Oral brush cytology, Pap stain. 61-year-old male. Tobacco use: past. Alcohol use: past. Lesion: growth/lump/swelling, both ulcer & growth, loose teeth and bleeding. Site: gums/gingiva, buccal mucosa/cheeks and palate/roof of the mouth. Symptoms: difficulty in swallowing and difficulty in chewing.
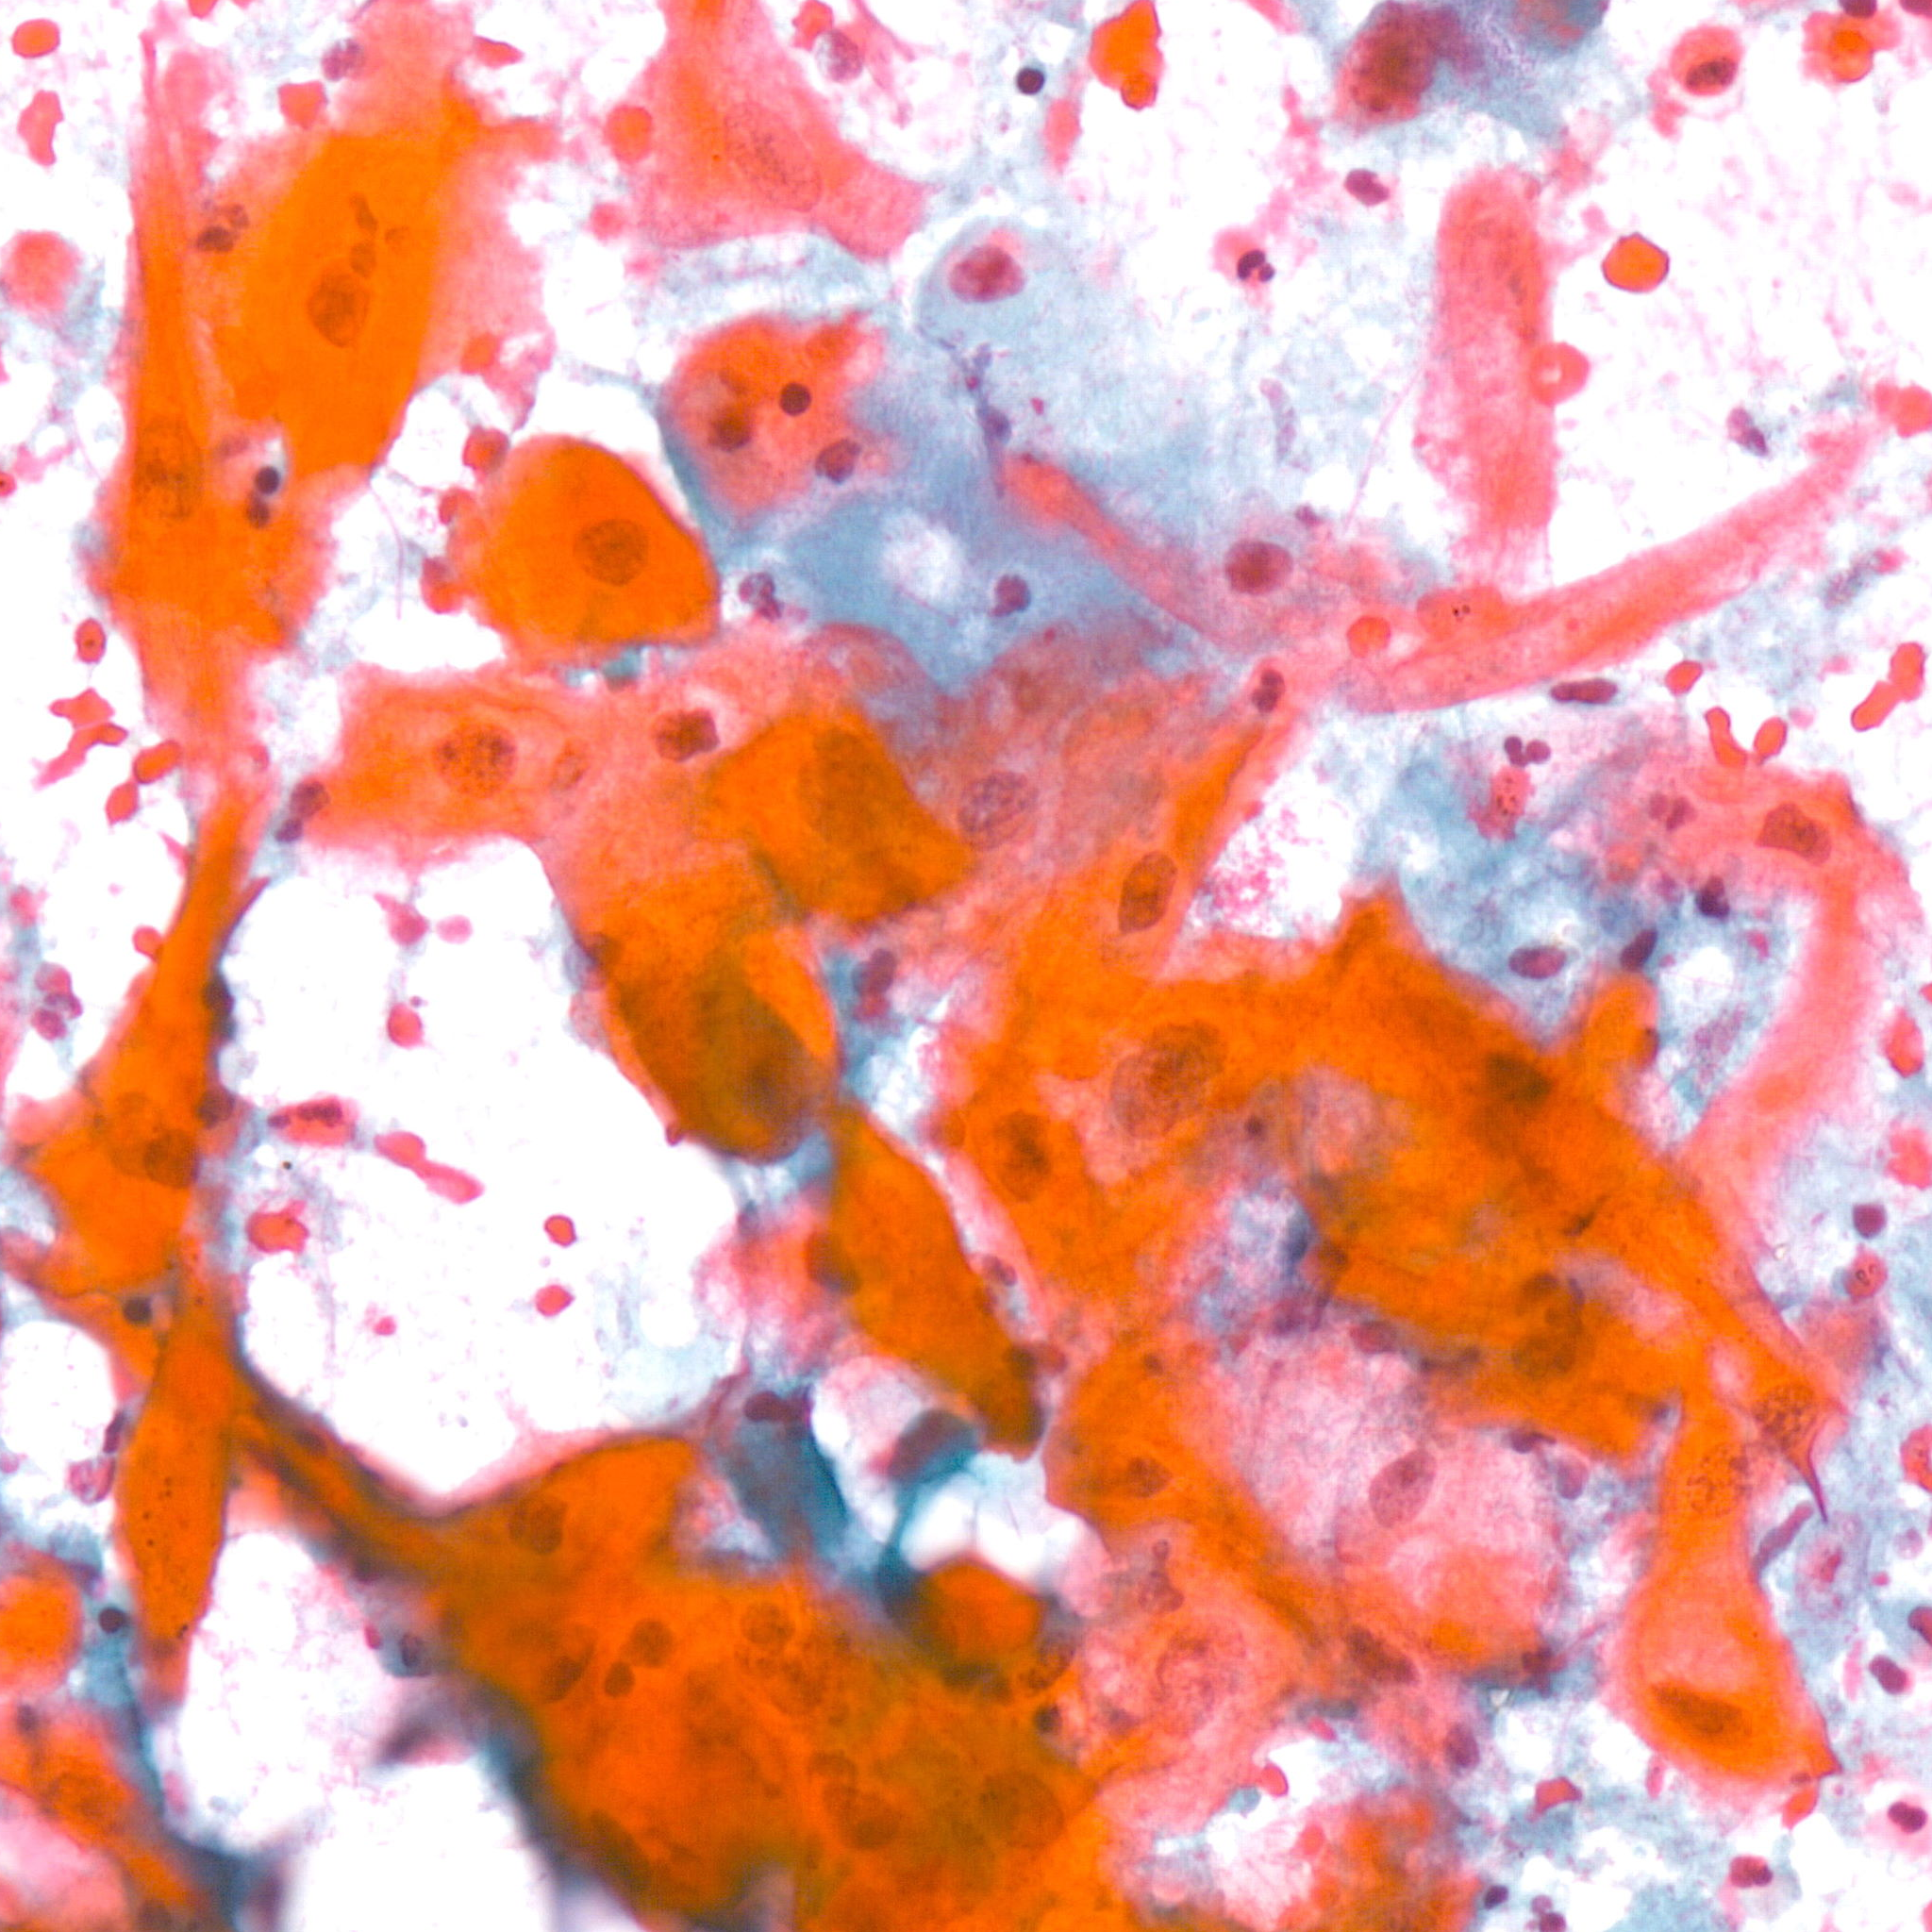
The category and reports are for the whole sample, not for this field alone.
Cytological category of the sample: IV of IV, malignant cells.
First report, for the patient: Squamous cell carcinoma.
Second report, for this slide: Malignant and atypia cells are seen; SCC.
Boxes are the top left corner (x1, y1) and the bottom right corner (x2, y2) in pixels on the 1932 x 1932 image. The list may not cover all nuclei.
Nuclei: x1=1840, y1=0, x2=1877, y2=18; x1=725, y1=100, x2=817, y2=210; x1=950, y1=246, x2=1026, y2=305; x1=308, y1=271, x2=369, y2=344; x1=575, y1=519, x2=649, y2=583; x1=1224, y1=541, x2=1293, y2=595; x1=654, y1=709, x2=719, y2=759; x1=432, y1=724, x2=513, y2=796; x1=958, y1=774, x2=1035, y2=846; x1=1754, y1=808, x2=1826, y2=861; x1=1118, y1=853, x2=1176, y2=932; x1=1110, y1=1050, x2=1178, y2=1138; x1=100, y1=1099, x2=164, y2=1174; x1=994, y1=1114, x2=1049, y2=1200; x1=155, y1=1130, x2=198, y2=1185; x1=805, y1=1233, x2=855, y2=1291; x1=1369, y1=1452, x2=1437, y2=1529; x1=981, y1=1774, x2=1062, y2=1850; x1=1886, y1=1799, x2=1927, y2=1834